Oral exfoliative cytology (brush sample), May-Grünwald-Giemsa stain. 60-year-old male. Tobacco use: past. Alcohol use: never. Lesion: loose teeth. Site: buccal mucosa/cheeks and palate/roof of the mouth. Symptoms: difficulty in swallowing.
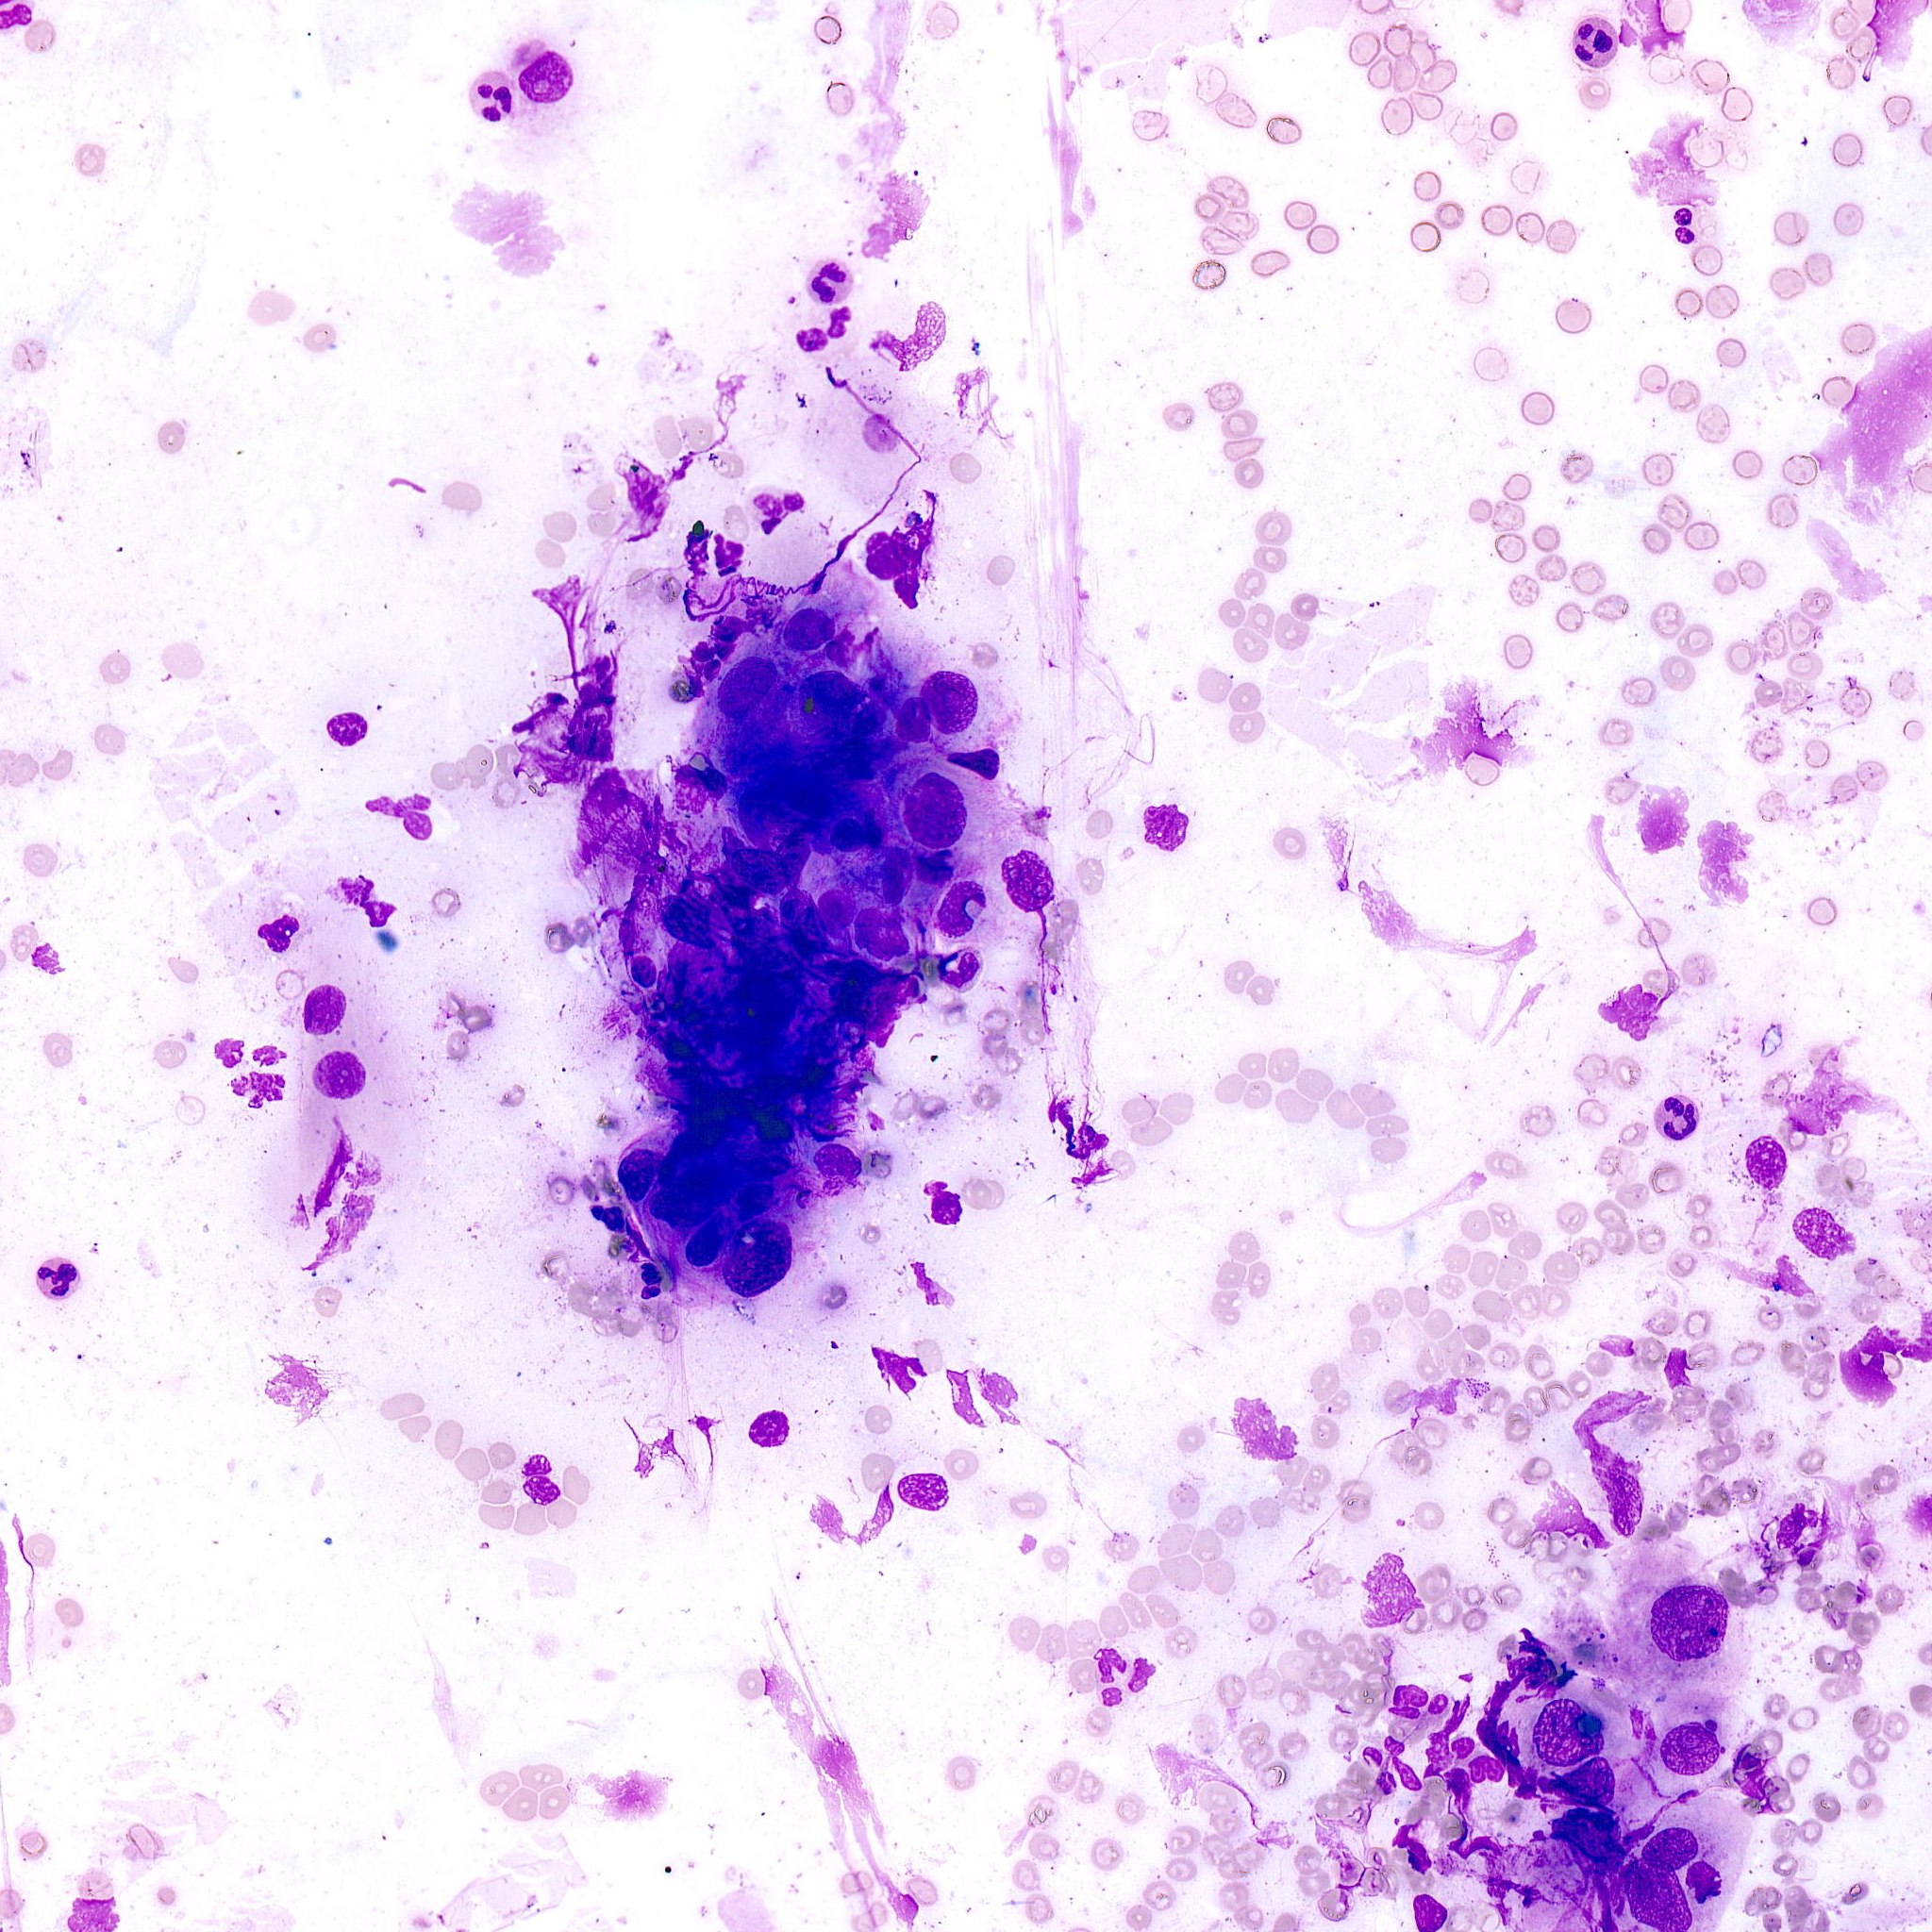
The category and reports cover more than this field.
Cytological category of the sample: IV of IV, malignant cells.
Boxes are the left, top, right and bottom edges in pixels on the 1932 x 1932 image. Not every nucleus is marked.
Nuclei: left=785, top=609, right=835, bottom=649; left=720, top=658, right=774, bottom=716; left=919, top=672, right=977, bottom=735; left=903, top=773, right=966, bottom=848; left=733, top=849, right=789, bottom=891; left=1003, top=850, right=1052, bottom=911; left=853, top=908, right=908, bottom=960; left=631, top=956, right=656, bottom=987; left=304, top=986, right=345, bottom=1035; left=313, top=1051, right=366, bottom=1099; left=815, top=1143, right=861, bottom=1179; left=725, top=1219, right=791, bottom=1297; left=1652, top=1585, right=1728, bottom=1661; left=1535, top=1699, right=1604, bottom=1767; left=1661, top=1723, right=1719, bottom=1774; left=1540, top=1757, right=1614, bottom=1805; left=1549, top=1807, right=1624, bottom=1874; left=1622, top=1861, right=1691, bottom=1932
Patient's initial cytology report: Squamous cell carcinoma with chronic ulceration and acute chronic inflammation.
Review of this slide: Malignant cells, binucleation, bizarre nucleus; SCC.